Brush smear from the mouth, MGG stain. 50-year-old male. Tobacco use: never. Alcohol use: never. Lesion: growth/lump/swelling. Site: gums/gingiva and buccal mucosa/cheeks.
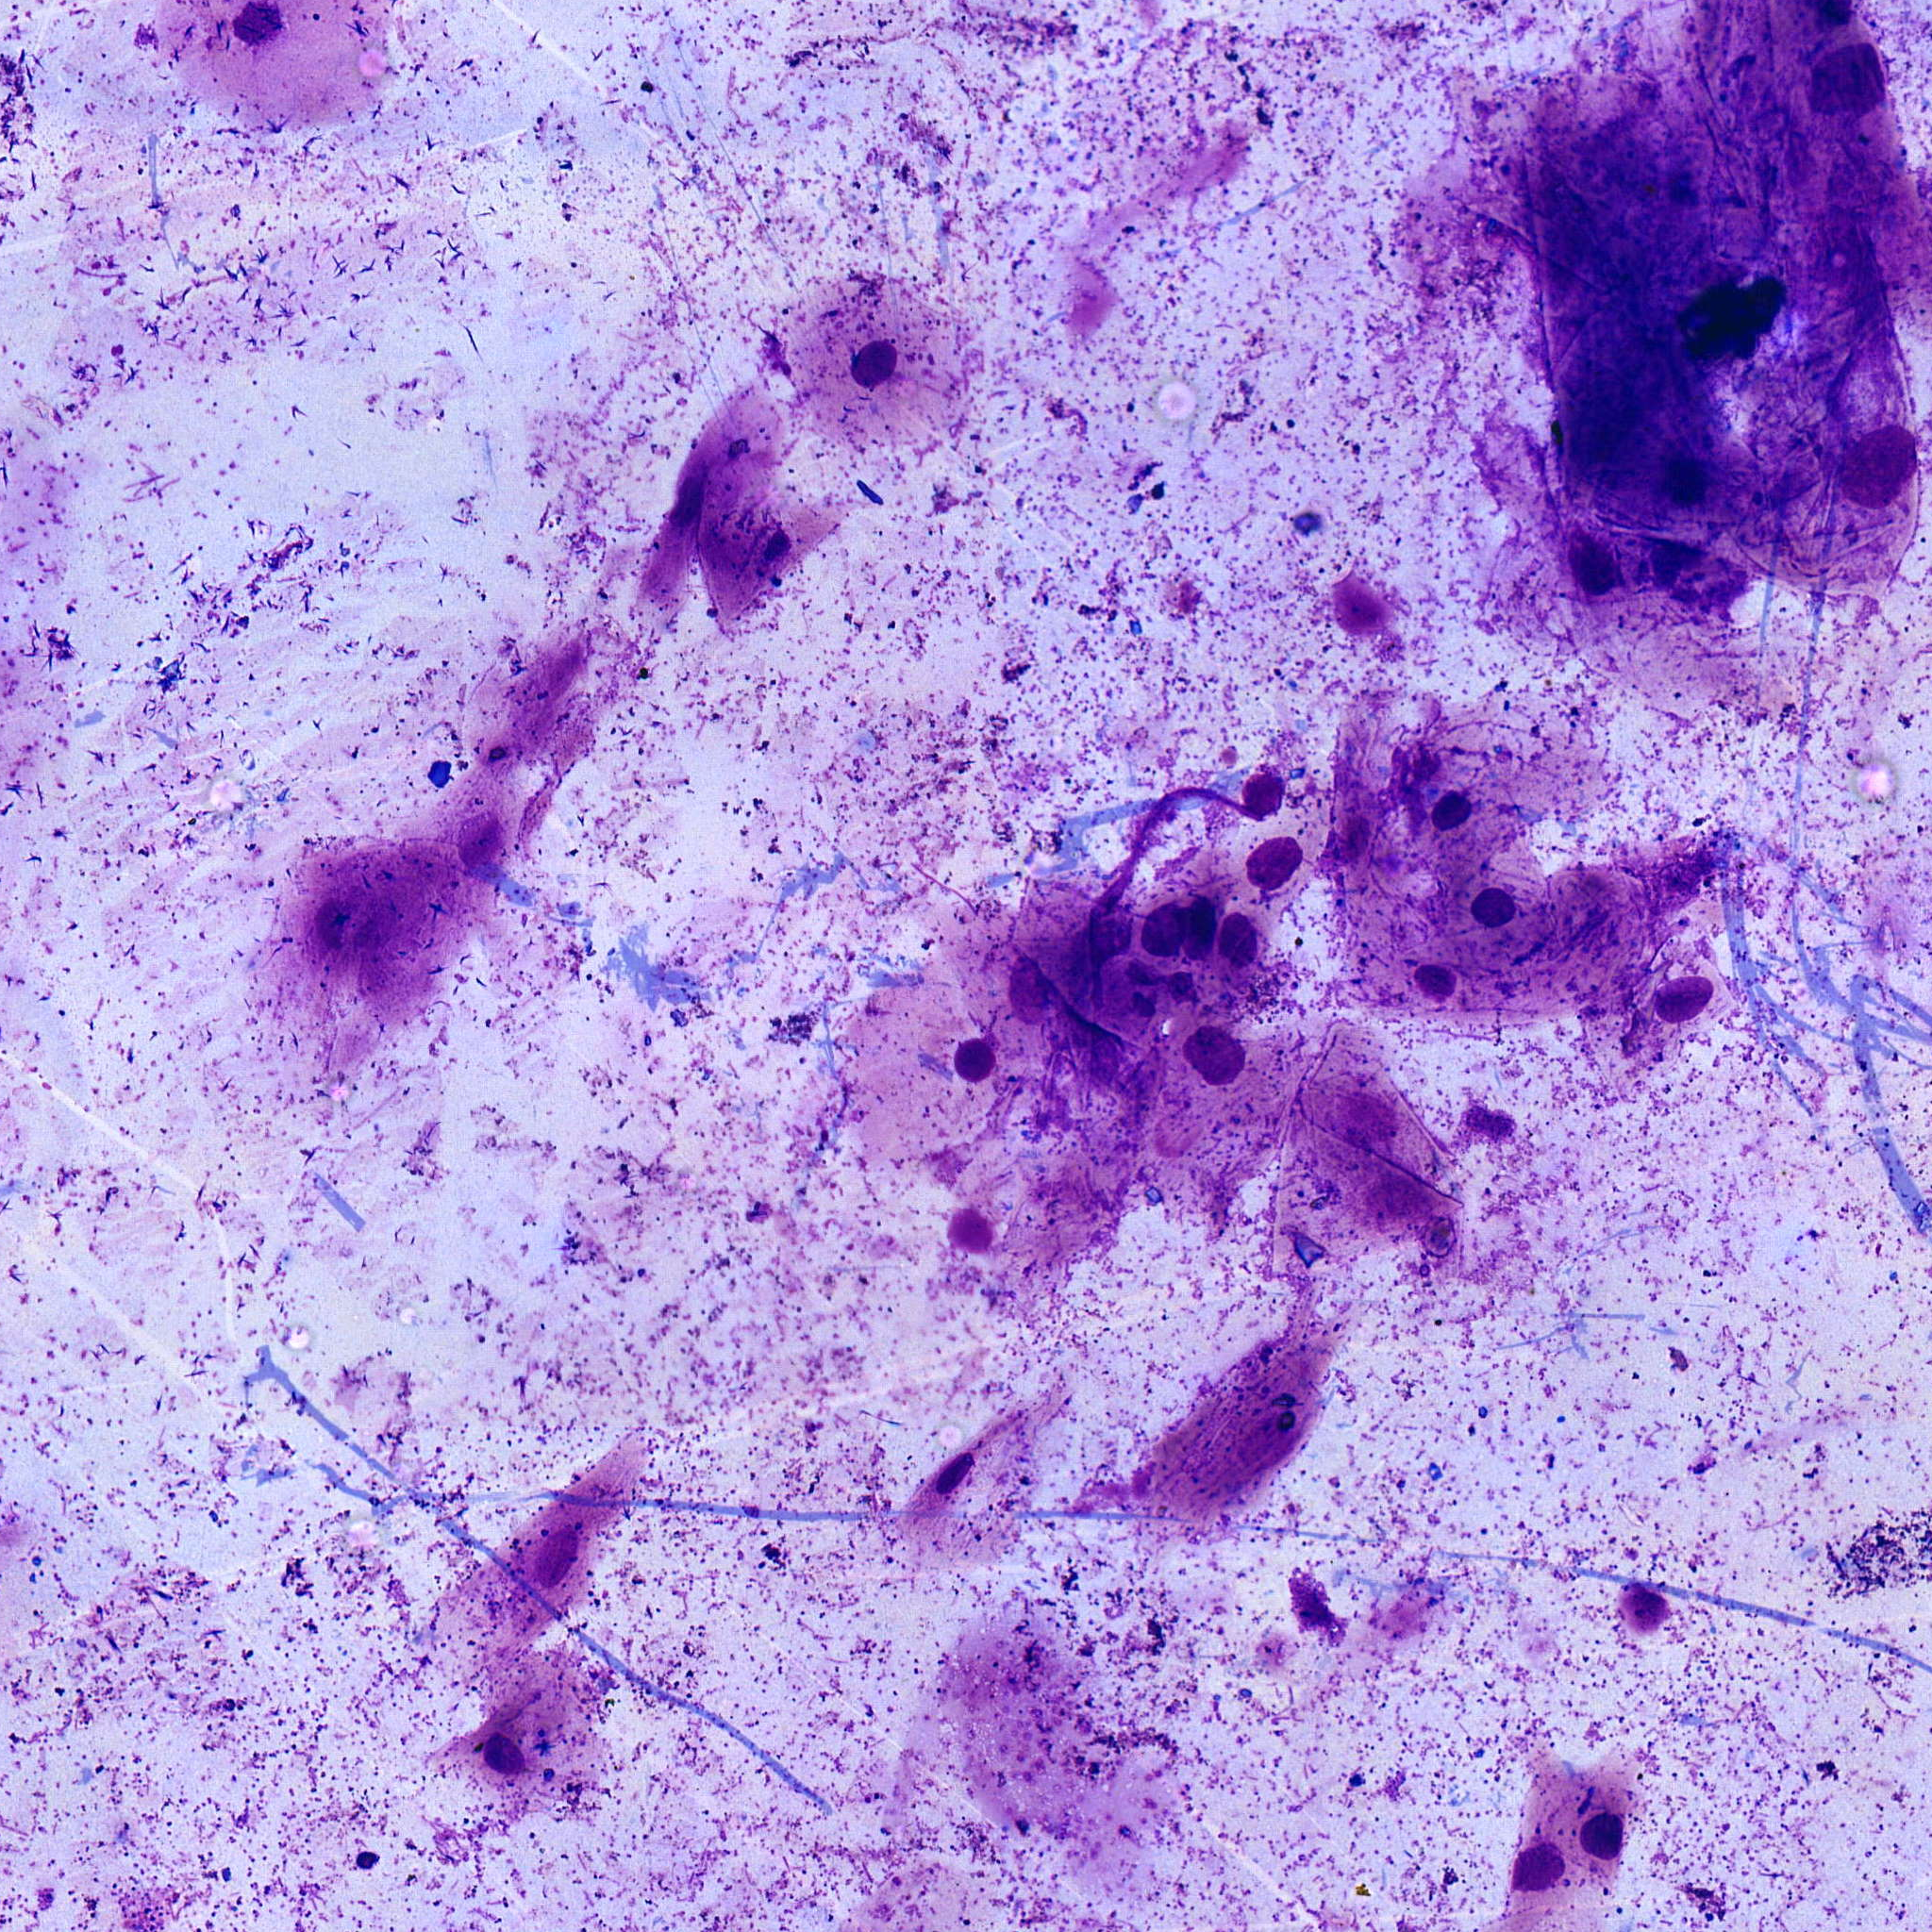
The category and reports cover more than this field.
Cytological category of the sample: IV of IV, malignant cells.
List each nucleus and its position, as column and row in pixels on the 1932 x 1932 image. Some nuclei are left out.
Nuclei: column 258, row 22; column 1846, row 78; column 873, row 365; column 1880, row 468; column 688, row 502; column 1591, row 566; column 1450, row 810; column 1274, row 864; column 1492, row 908; column 332, row 924; column 1163, row 931; column 1239, row 939; column 1435, row 983; column 1029, row 991; column 1682, row 999; column 1213, row 1055; column 974, row 1060; column 555, row 1557; column 506, row 1753; column 1601, row 1836; column 1537, row 1866
Original report on the patient: Squamous cell carcinoma.
Later read of this slide: Atypical cells; SCC.